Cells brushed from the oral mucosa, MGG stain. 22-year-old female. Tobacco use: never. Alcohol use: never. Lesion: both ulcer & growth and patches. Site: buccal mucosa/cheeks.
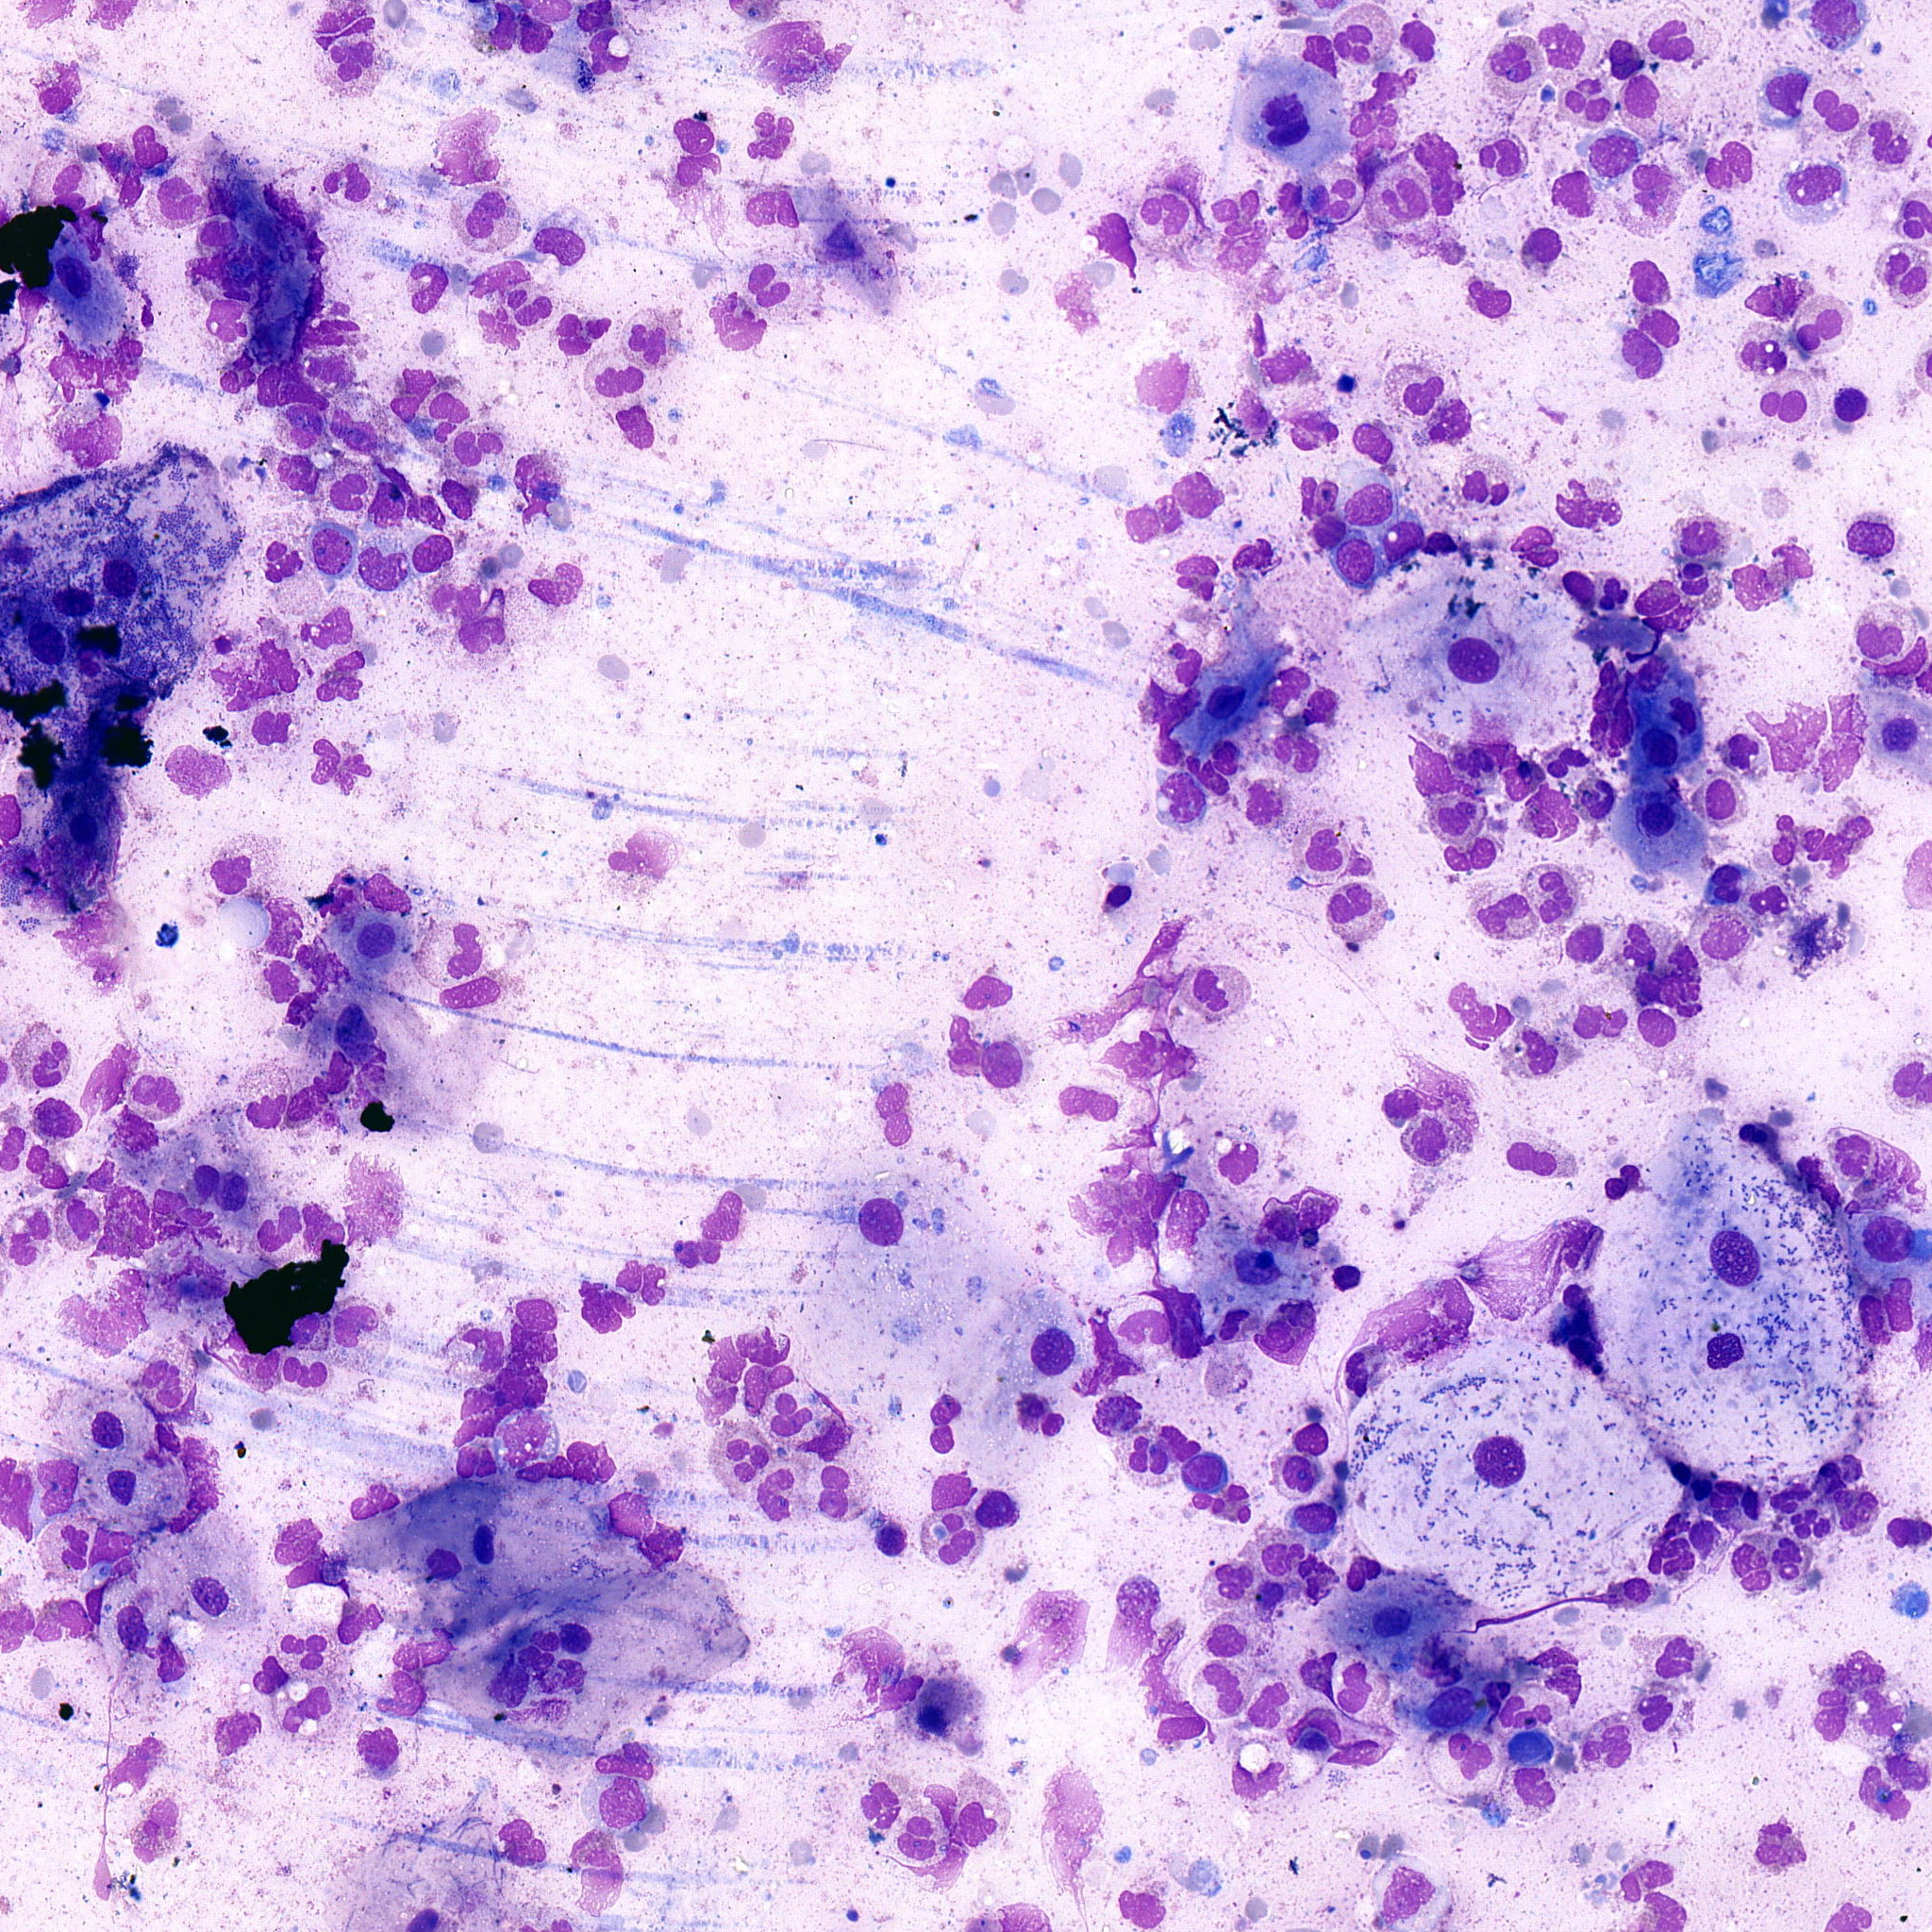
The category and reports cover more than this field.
Sample category II or III (scale I to IV): mild changes up to atypical or suspicious cells, not definitely malignant.
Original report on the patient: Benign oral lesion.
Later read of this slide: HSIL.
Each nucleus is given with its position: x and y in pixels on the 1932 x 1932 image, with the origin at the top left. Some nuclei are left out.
Nuclei: x=1285, y=119; x=72, y=277; x=120, y=579; x=72, y=603; x=47, y=644; x=1473, y=661; x=1226, y=702; x=1659, y=745; x=1657, y=820; x=83, y=830; x=207, y=1182; x=232, y=1192; x=1734, y=1258; x=1257, y=1267; x=1501, y=1461; x=483, y=1544; x=1391, y=1621; x=575, y=1638; x=1450, y=1708